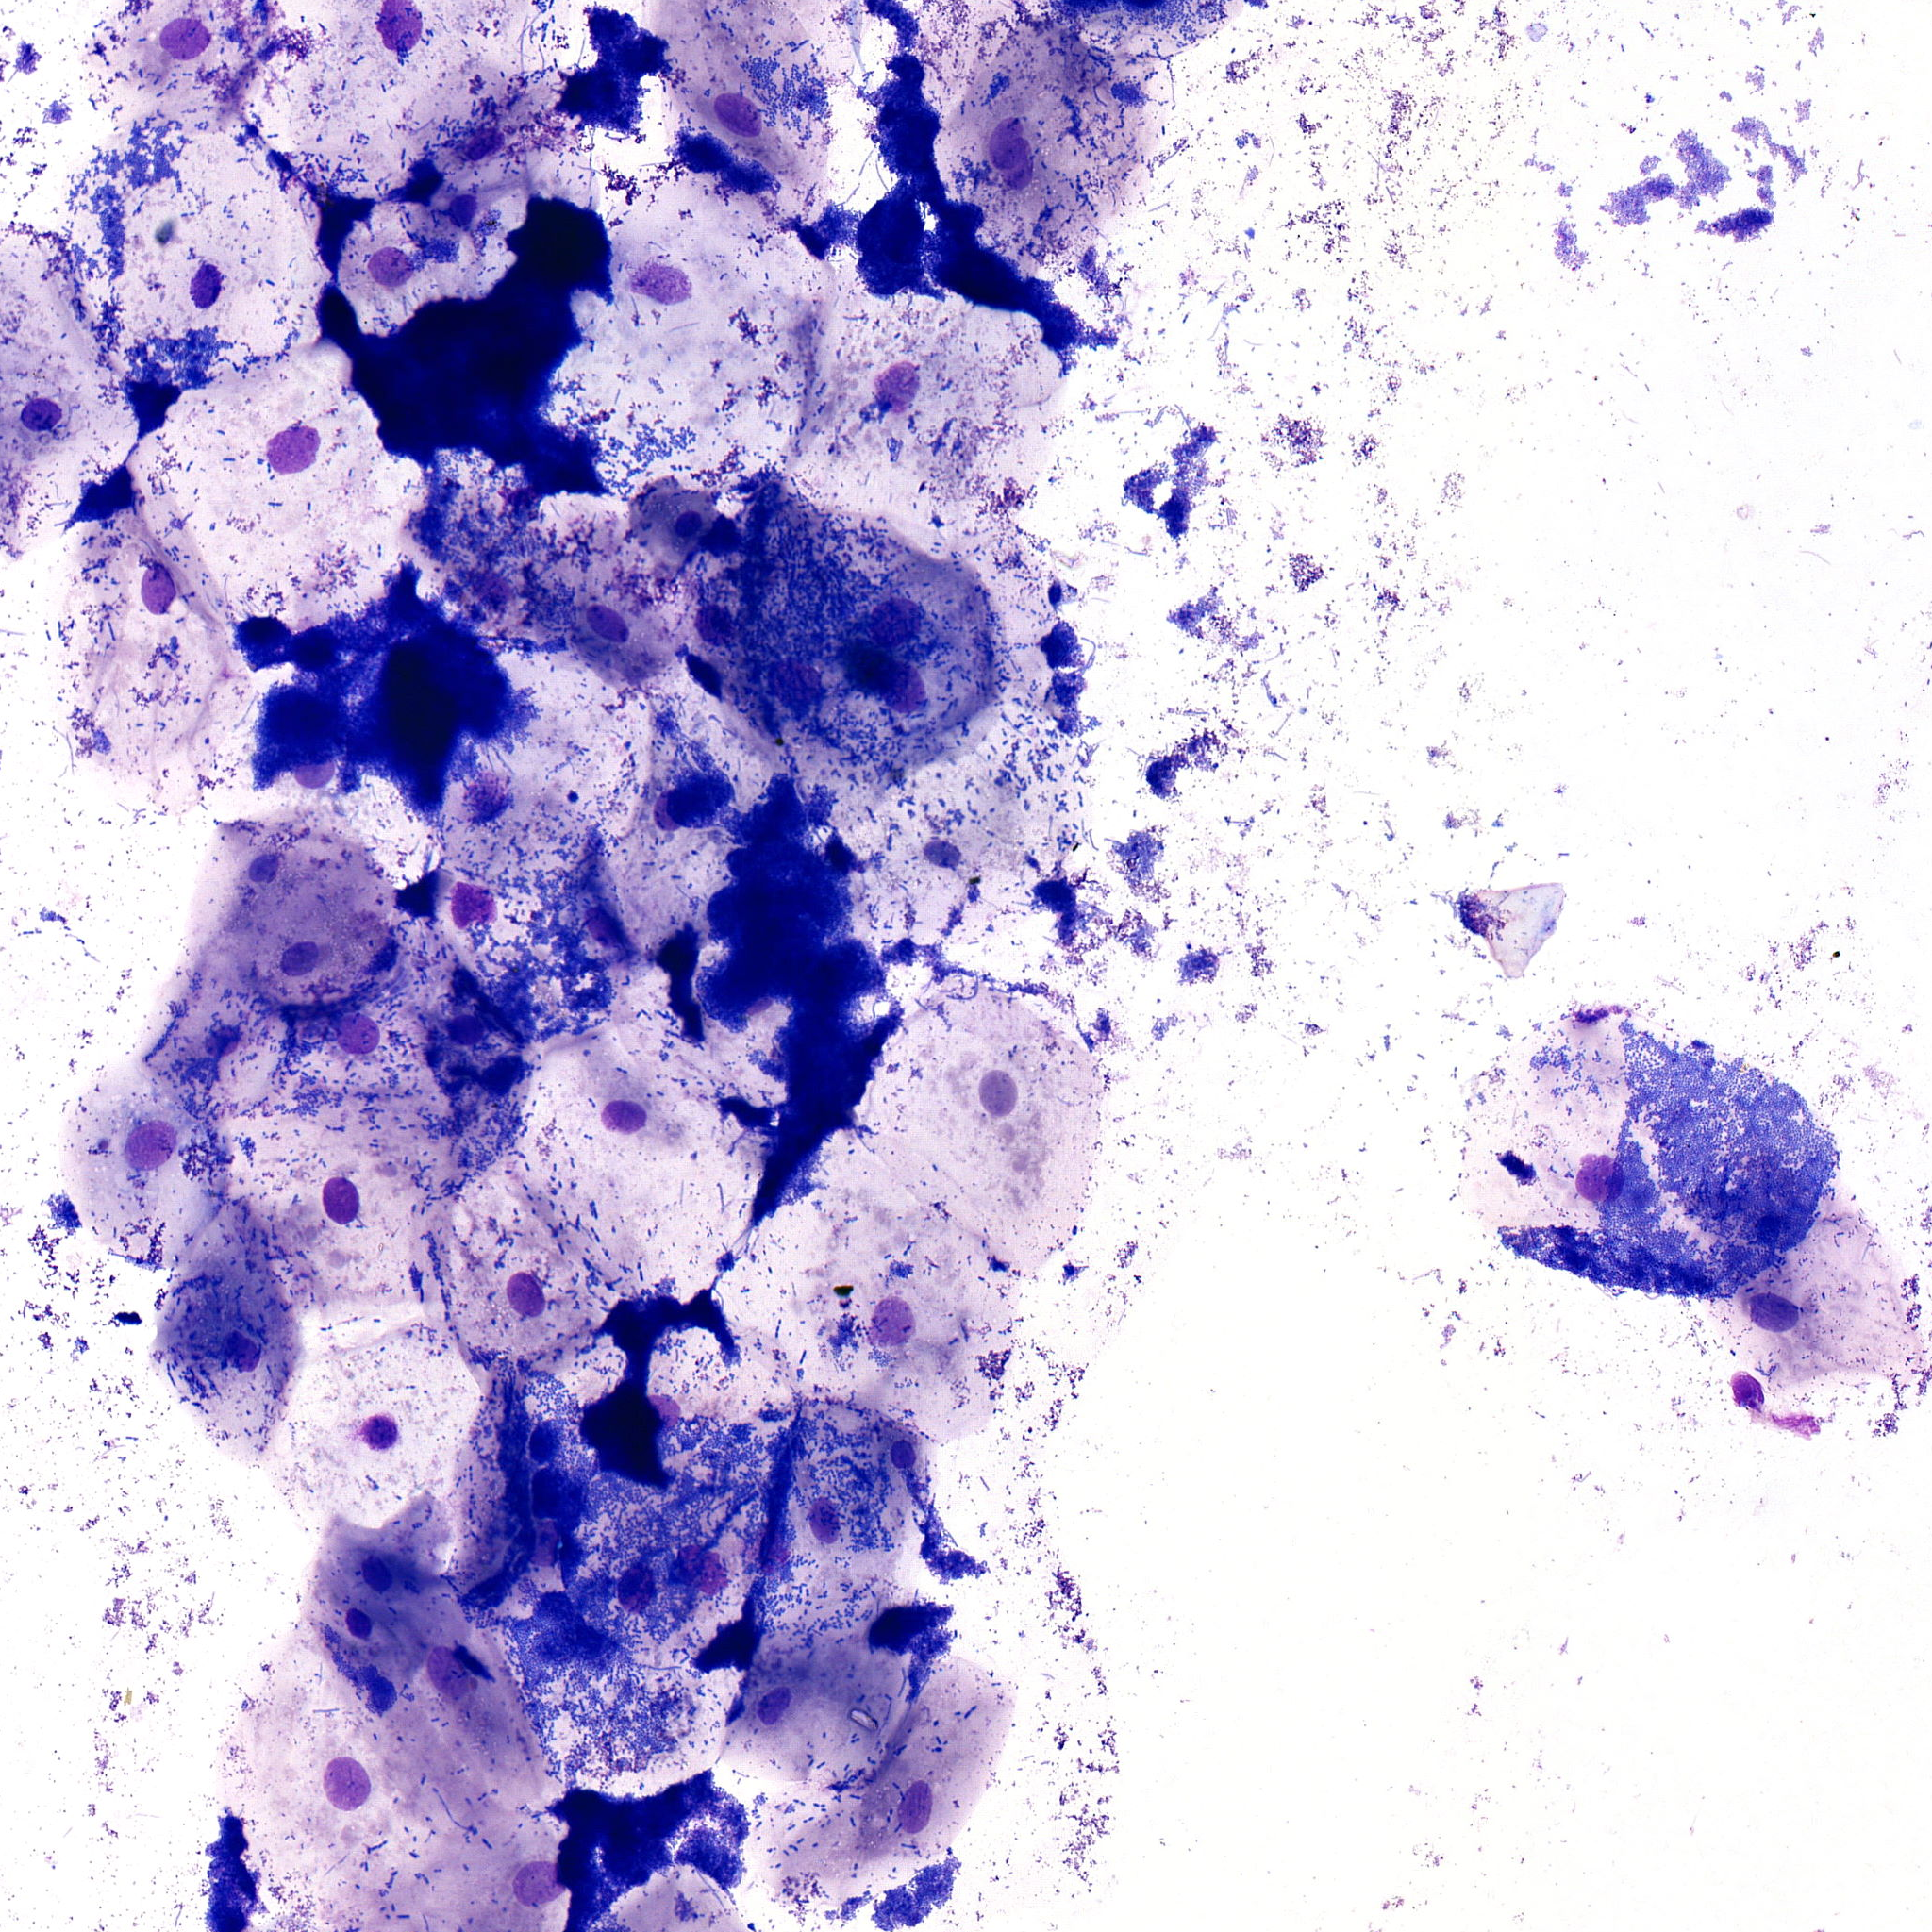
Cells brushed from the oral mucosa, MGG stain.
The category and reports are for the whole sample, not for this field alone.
Cytological category of the sample: I of IV, normal or benign squamous epithelial cells, no cytological atypia.
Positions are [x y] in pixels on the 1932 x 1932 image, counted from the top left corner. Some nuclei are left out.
Nuclei: [400 25]; [185 38]; [738 114]; [1007 144]; [390 266]; [660 285]; [205 286]; [897 387]; [42 415]; [293 451]; [158 589]; [490 590]; [897 623]; [607 623]; [715 625]; [298 958]; [358 1033]; [998 1093]; [624 1117]; [152 1146]; [1599 1179]; [341 1200]; [526 1295]; [1774 1313]; [893 1322]; [242 1351]; [380 1432]; [824 1520]; [705 1571]; [449 1672]; [774 1707]; [347 1784]; [916 1806]; [539 1883]
Original report on the patient: Normal.
Later read of this slide: NILM.